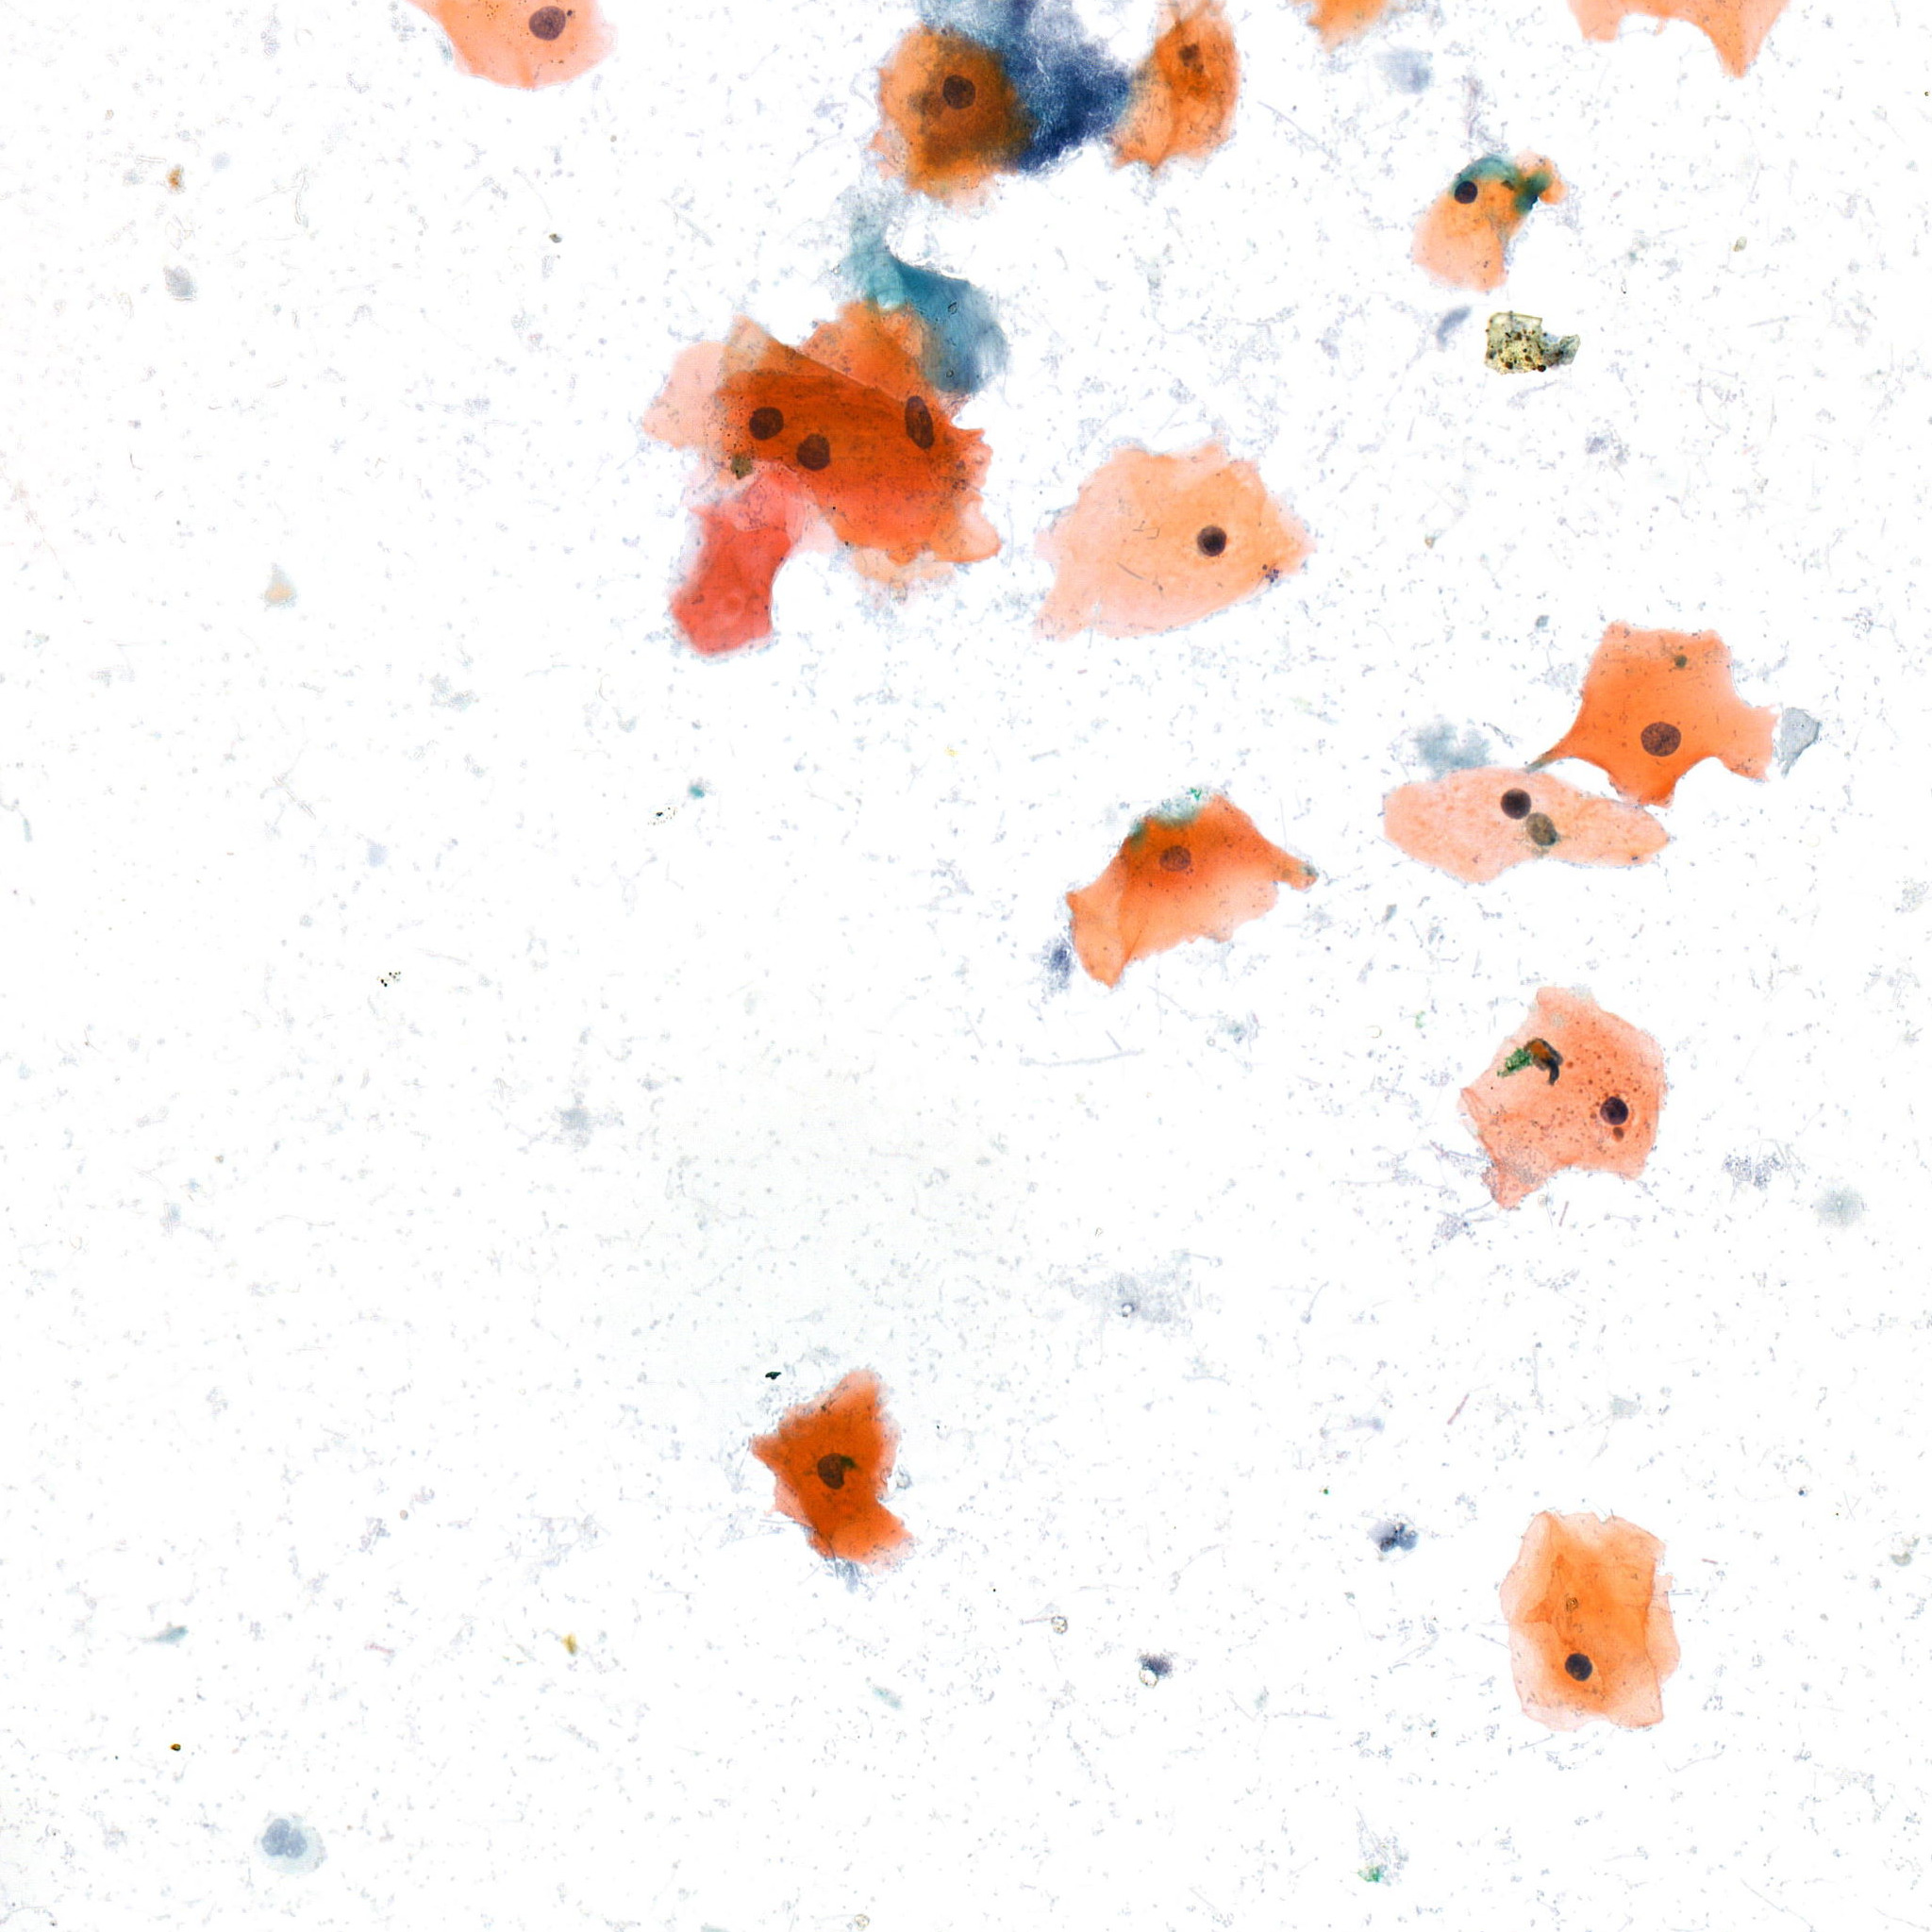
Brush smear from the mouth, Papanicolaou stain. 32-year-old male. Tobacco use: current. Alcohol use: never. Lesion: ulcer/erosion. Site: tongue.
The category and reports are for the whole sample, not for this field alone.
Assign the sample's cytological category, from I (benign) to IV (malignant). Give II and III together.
Category I: benign squamous cells without atypia.
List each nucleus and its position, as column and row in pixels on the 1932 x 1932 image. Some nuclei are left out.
Nuclei: column 547, row 23; column 959, row 92; column 1465, row 192; column 919, row 423; column 767, row 424; column 815, row 451; column 1212, row 541; column 1662, row 738; column 1541, row 829; column 1175, row 858; column 1615, row 1111; column 832, row 1470; column 1578, row 1666
Original report on the patient: Normal.
Later read of this slide: NILM.